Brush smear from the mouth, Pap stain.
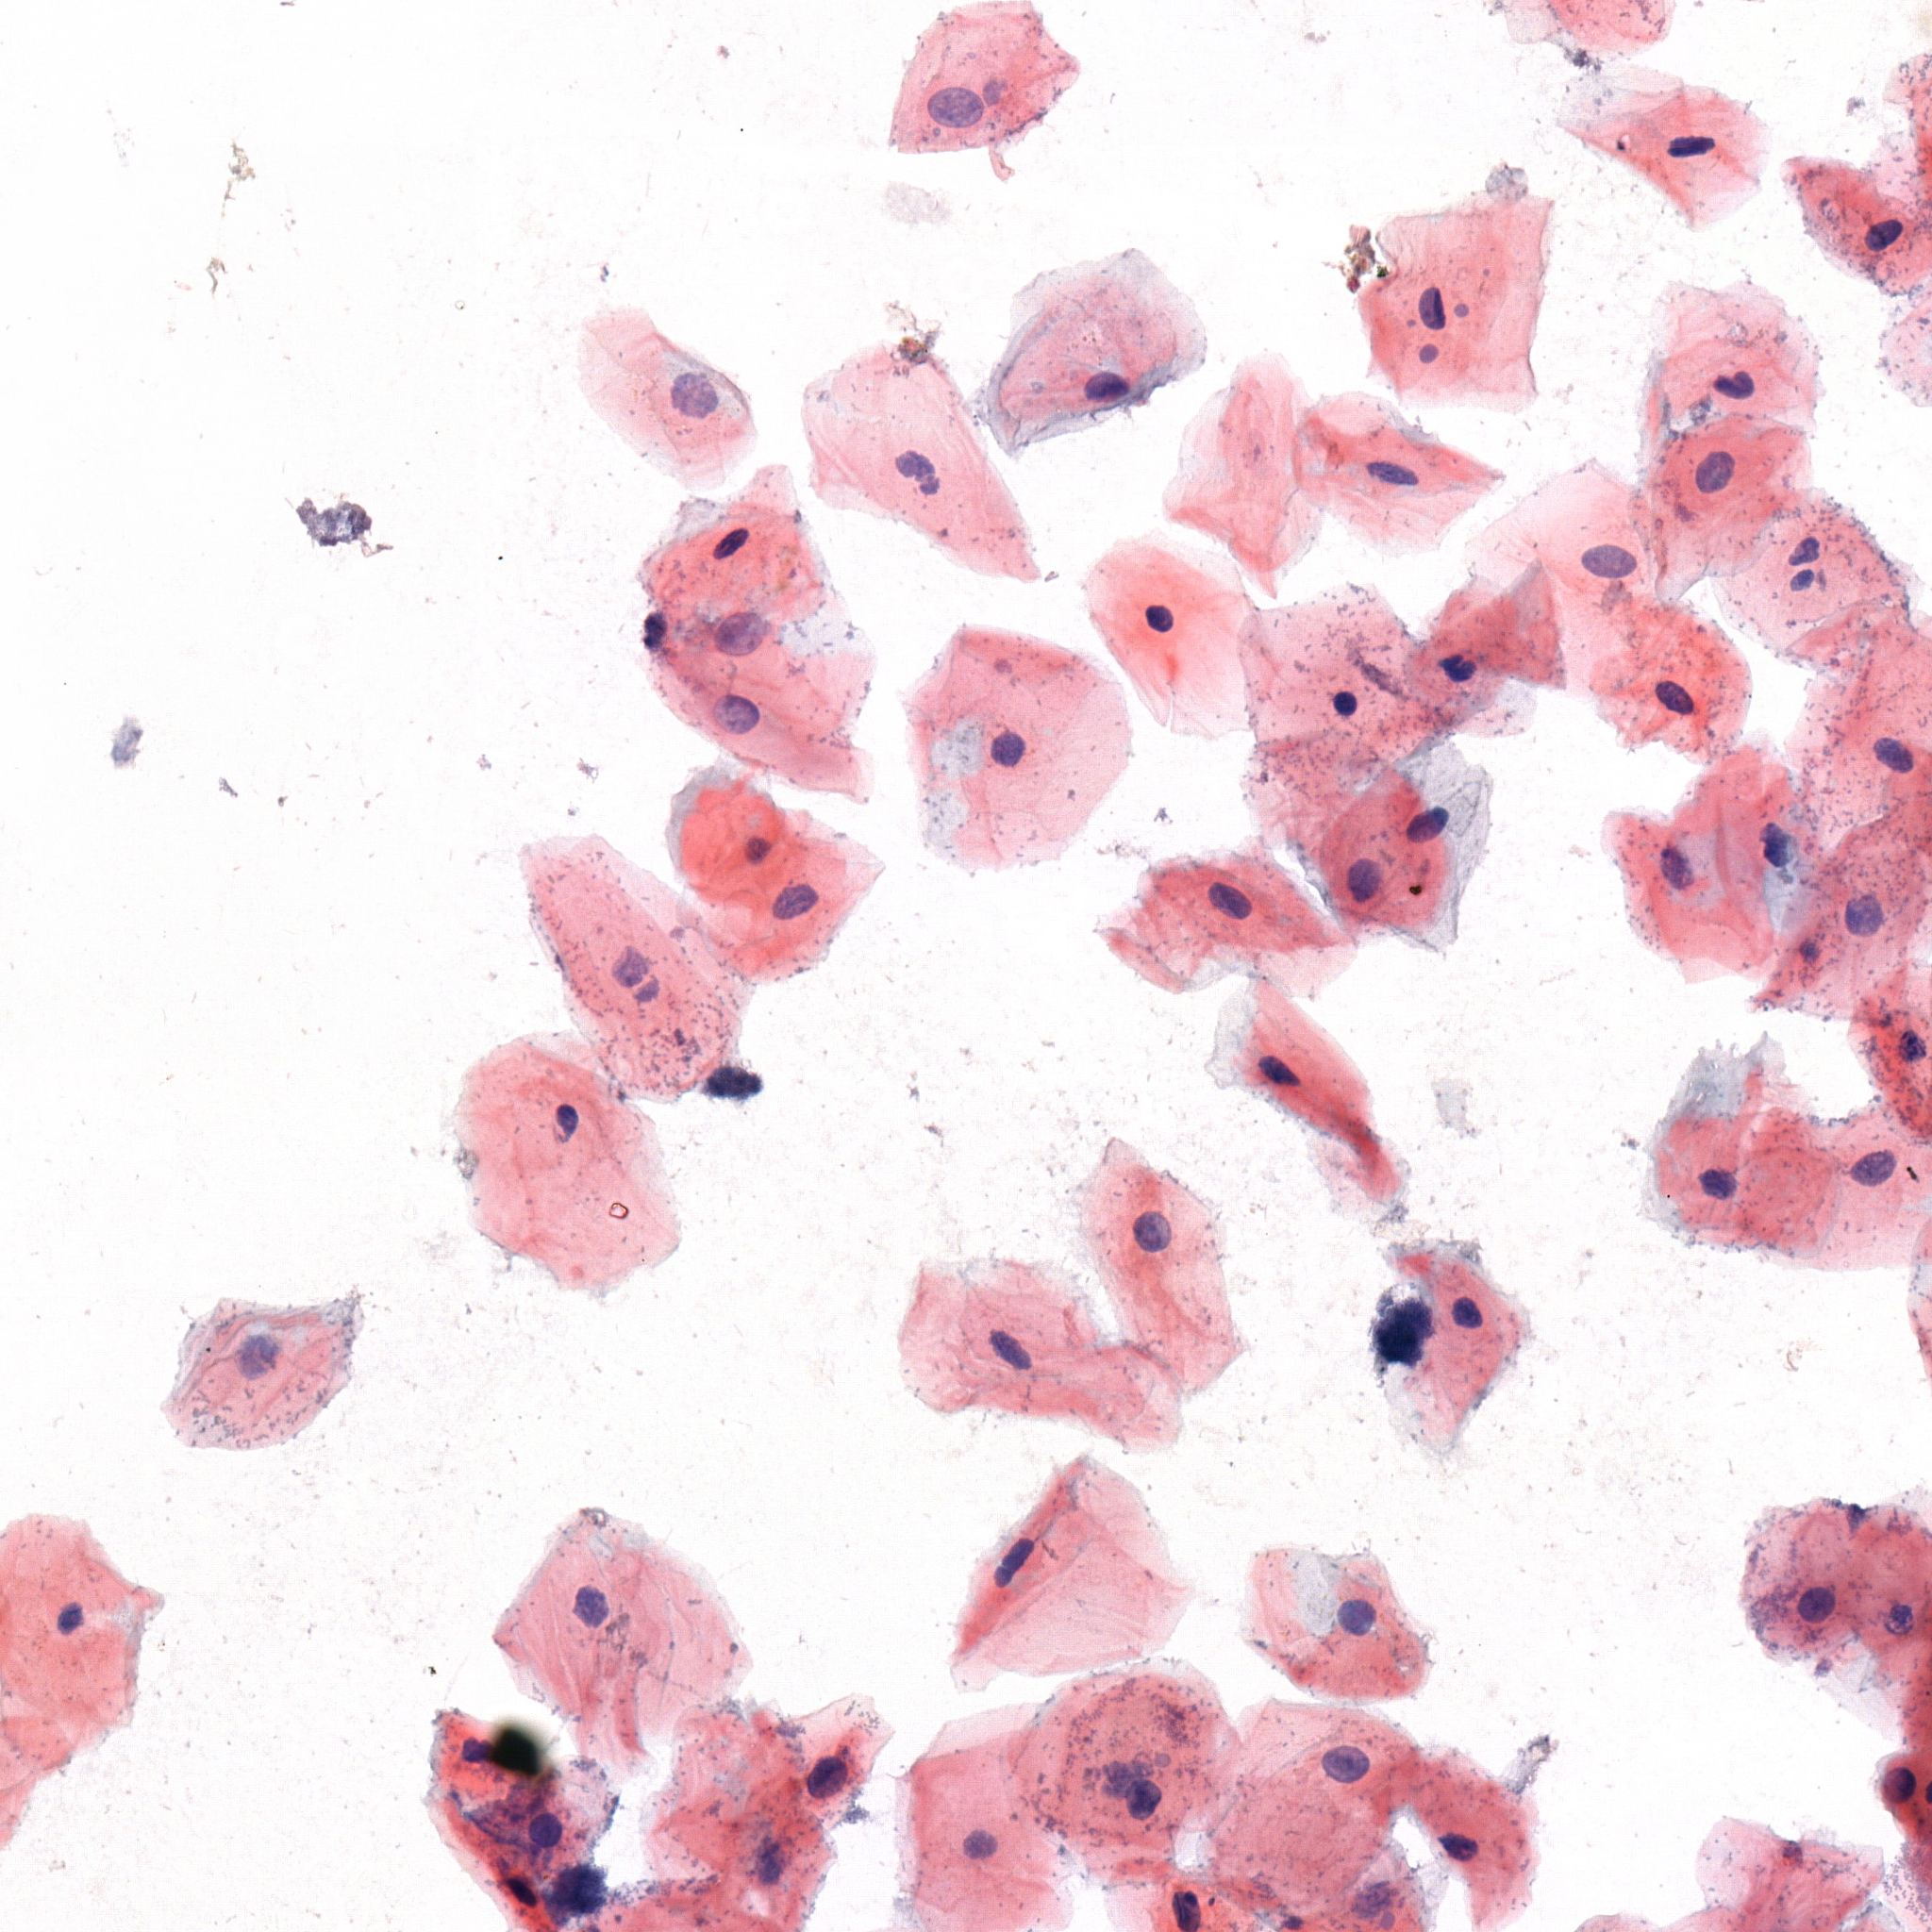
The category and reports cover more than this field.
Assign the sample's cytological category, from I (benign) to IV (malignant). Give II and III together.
Category I: benign squamous cells without atypia.
Patient's initial cytology report: Superficial squamous epithelial cells in an amorphous background.
Review of this slide: NILM.
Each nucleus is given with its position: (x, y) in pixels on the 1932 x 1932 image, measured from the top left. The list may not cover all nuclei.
Nuclei: (955, 107); (1691, 147); (1884, 235); (1432, 308); (1734, 385); (1107, 388); (694, 394); (1715, 472); (918, 473); (1393, 474); (731, 543); (1804, 551); (1609, 562); (1159, 618); (742, 633); (1457, 668); (1674, 698); (1345, 704); (737, 714); (1008, 749); (1894, 755); (1426, 824); (1777, 845); (758, 849); (1677, 867); (1364, 880); (1230, 900); (795, 901); (1864, 915); (632, 967); (1279, 1071); (567, 1121); (1872, 1167); (1717, 1184); (1152, 1232); (1466, 1312); (1010, 1349); (256, 1356); (1014, 1563); (1817, 1604); (591, 1606); (1356, 1616); (70, 1619); (1345, 1764); (828, 1777); (1898, 1786); (1144, 1799); (545, 1830); (980, 1845); (1458, 1848); (522, 1891); (1186, 1912)